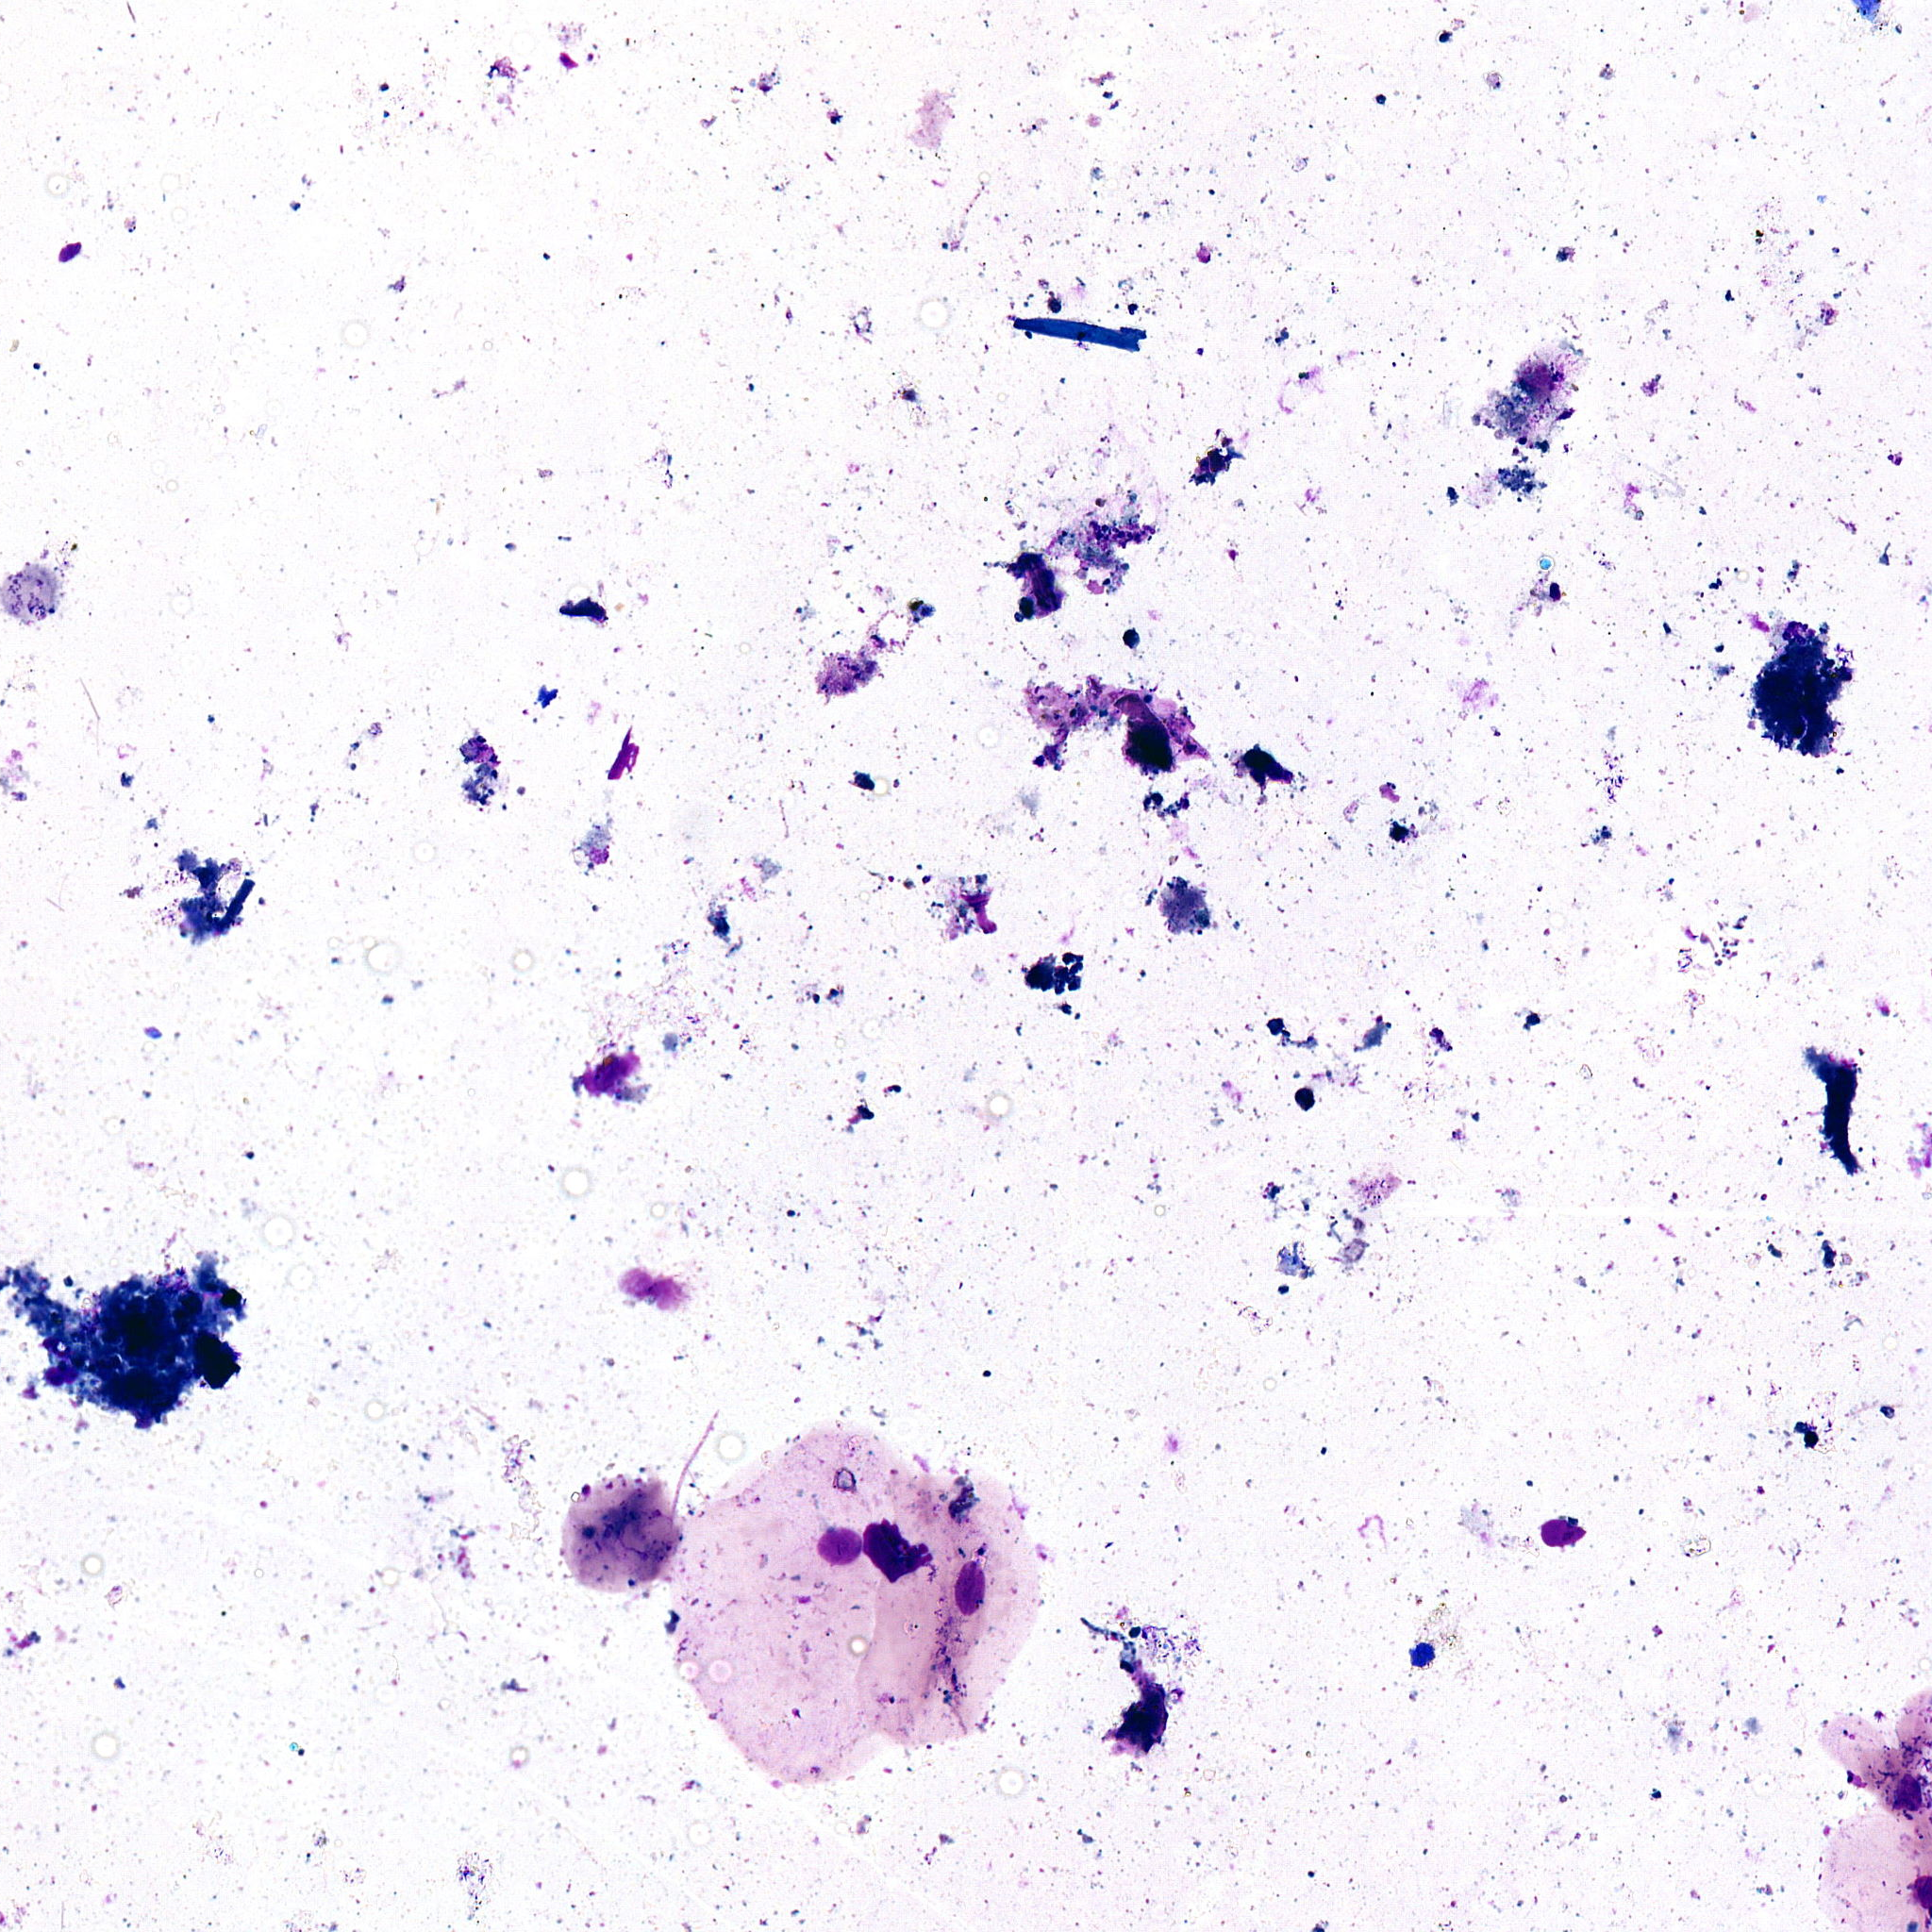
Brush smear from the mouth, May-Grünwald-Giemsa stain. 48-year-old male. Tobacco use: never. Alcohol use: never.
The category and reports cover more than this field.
Cytological category of the sample: I of IV, normal or benign squamous epithelial cells, no cytological atypia.
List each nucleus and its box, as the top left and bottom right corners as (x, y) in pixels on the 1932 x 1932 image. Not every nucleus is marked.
Nuclei: (817, 1527), (861, 1564); (955, 1561), (986, 1615); (1891, 1772), (1923, 1811); (1907, 1875), (1932, 1914)
First report, for the patient: Normal.
Second report, for this slide: NILM.